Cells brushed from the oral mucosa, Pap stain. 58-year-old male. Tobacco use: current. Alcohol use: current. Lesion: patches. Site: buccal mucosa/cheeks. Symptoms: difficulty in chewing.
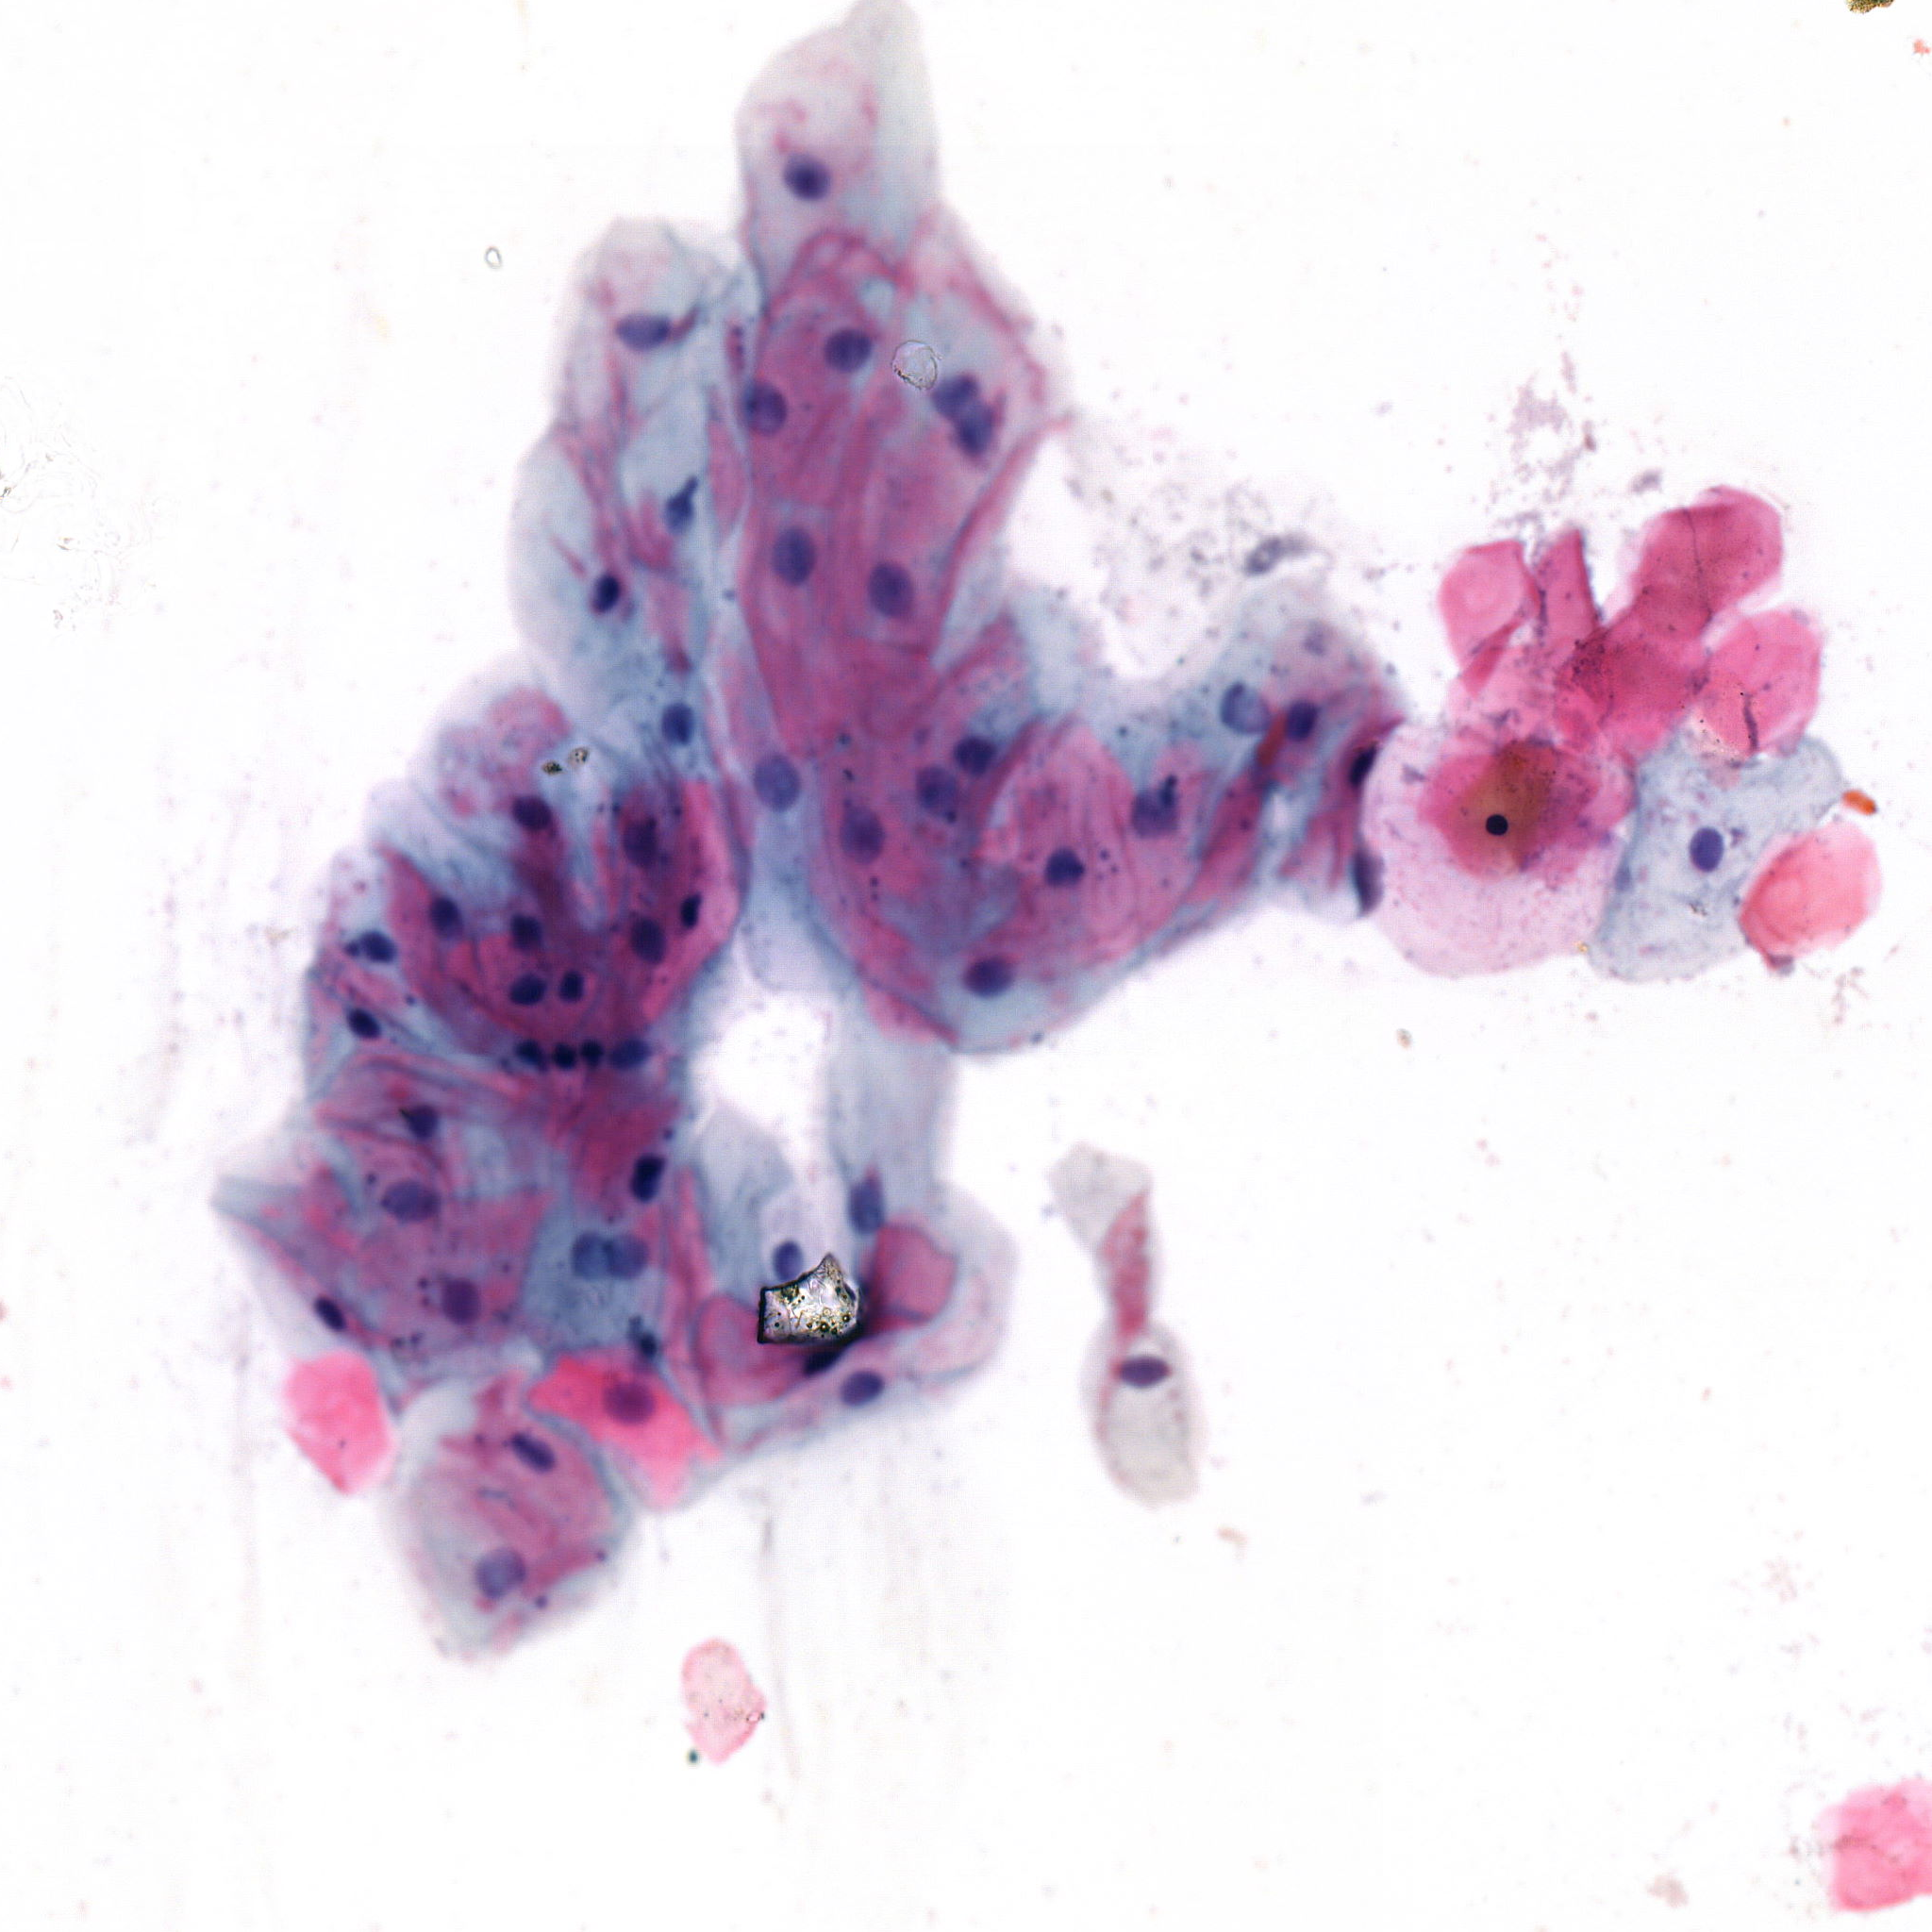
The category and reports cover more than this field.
Sample category I (scale I to IV): benign squamous cells without atypia.
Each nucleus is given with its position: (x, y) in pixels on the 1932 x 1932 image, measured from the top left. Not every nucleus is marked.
Nuclei: (806, 177); (644, 332); (848, 350); (958, 395); (766, 408); (977, 430); (793, 556); (891, 591); (607, 593); (1302, 721); (679, 724); (975, 755); (776, 782); (938, 794); (1155, 806); (532, 813); (1497, 825); (862, 832); (1707, 849); (1064, 867); (690, 910); (446, 918); (525, 933); (647, 941); (371, 946); (988, 977); (571, 986); (527, 989); (363, 1023); (631, 1055); (565, 1056); (419, 1123); (648, 1178); (410, 1201); (866, 1207); (624, 1257); (789, 1260); (461, 1301); (330, 1314); (1144, 1370); (863, 1388); (628, 1400); (532, 1451); (500, 1576)
Original report on the patient: Normal.
Later read of this slide: NILM.